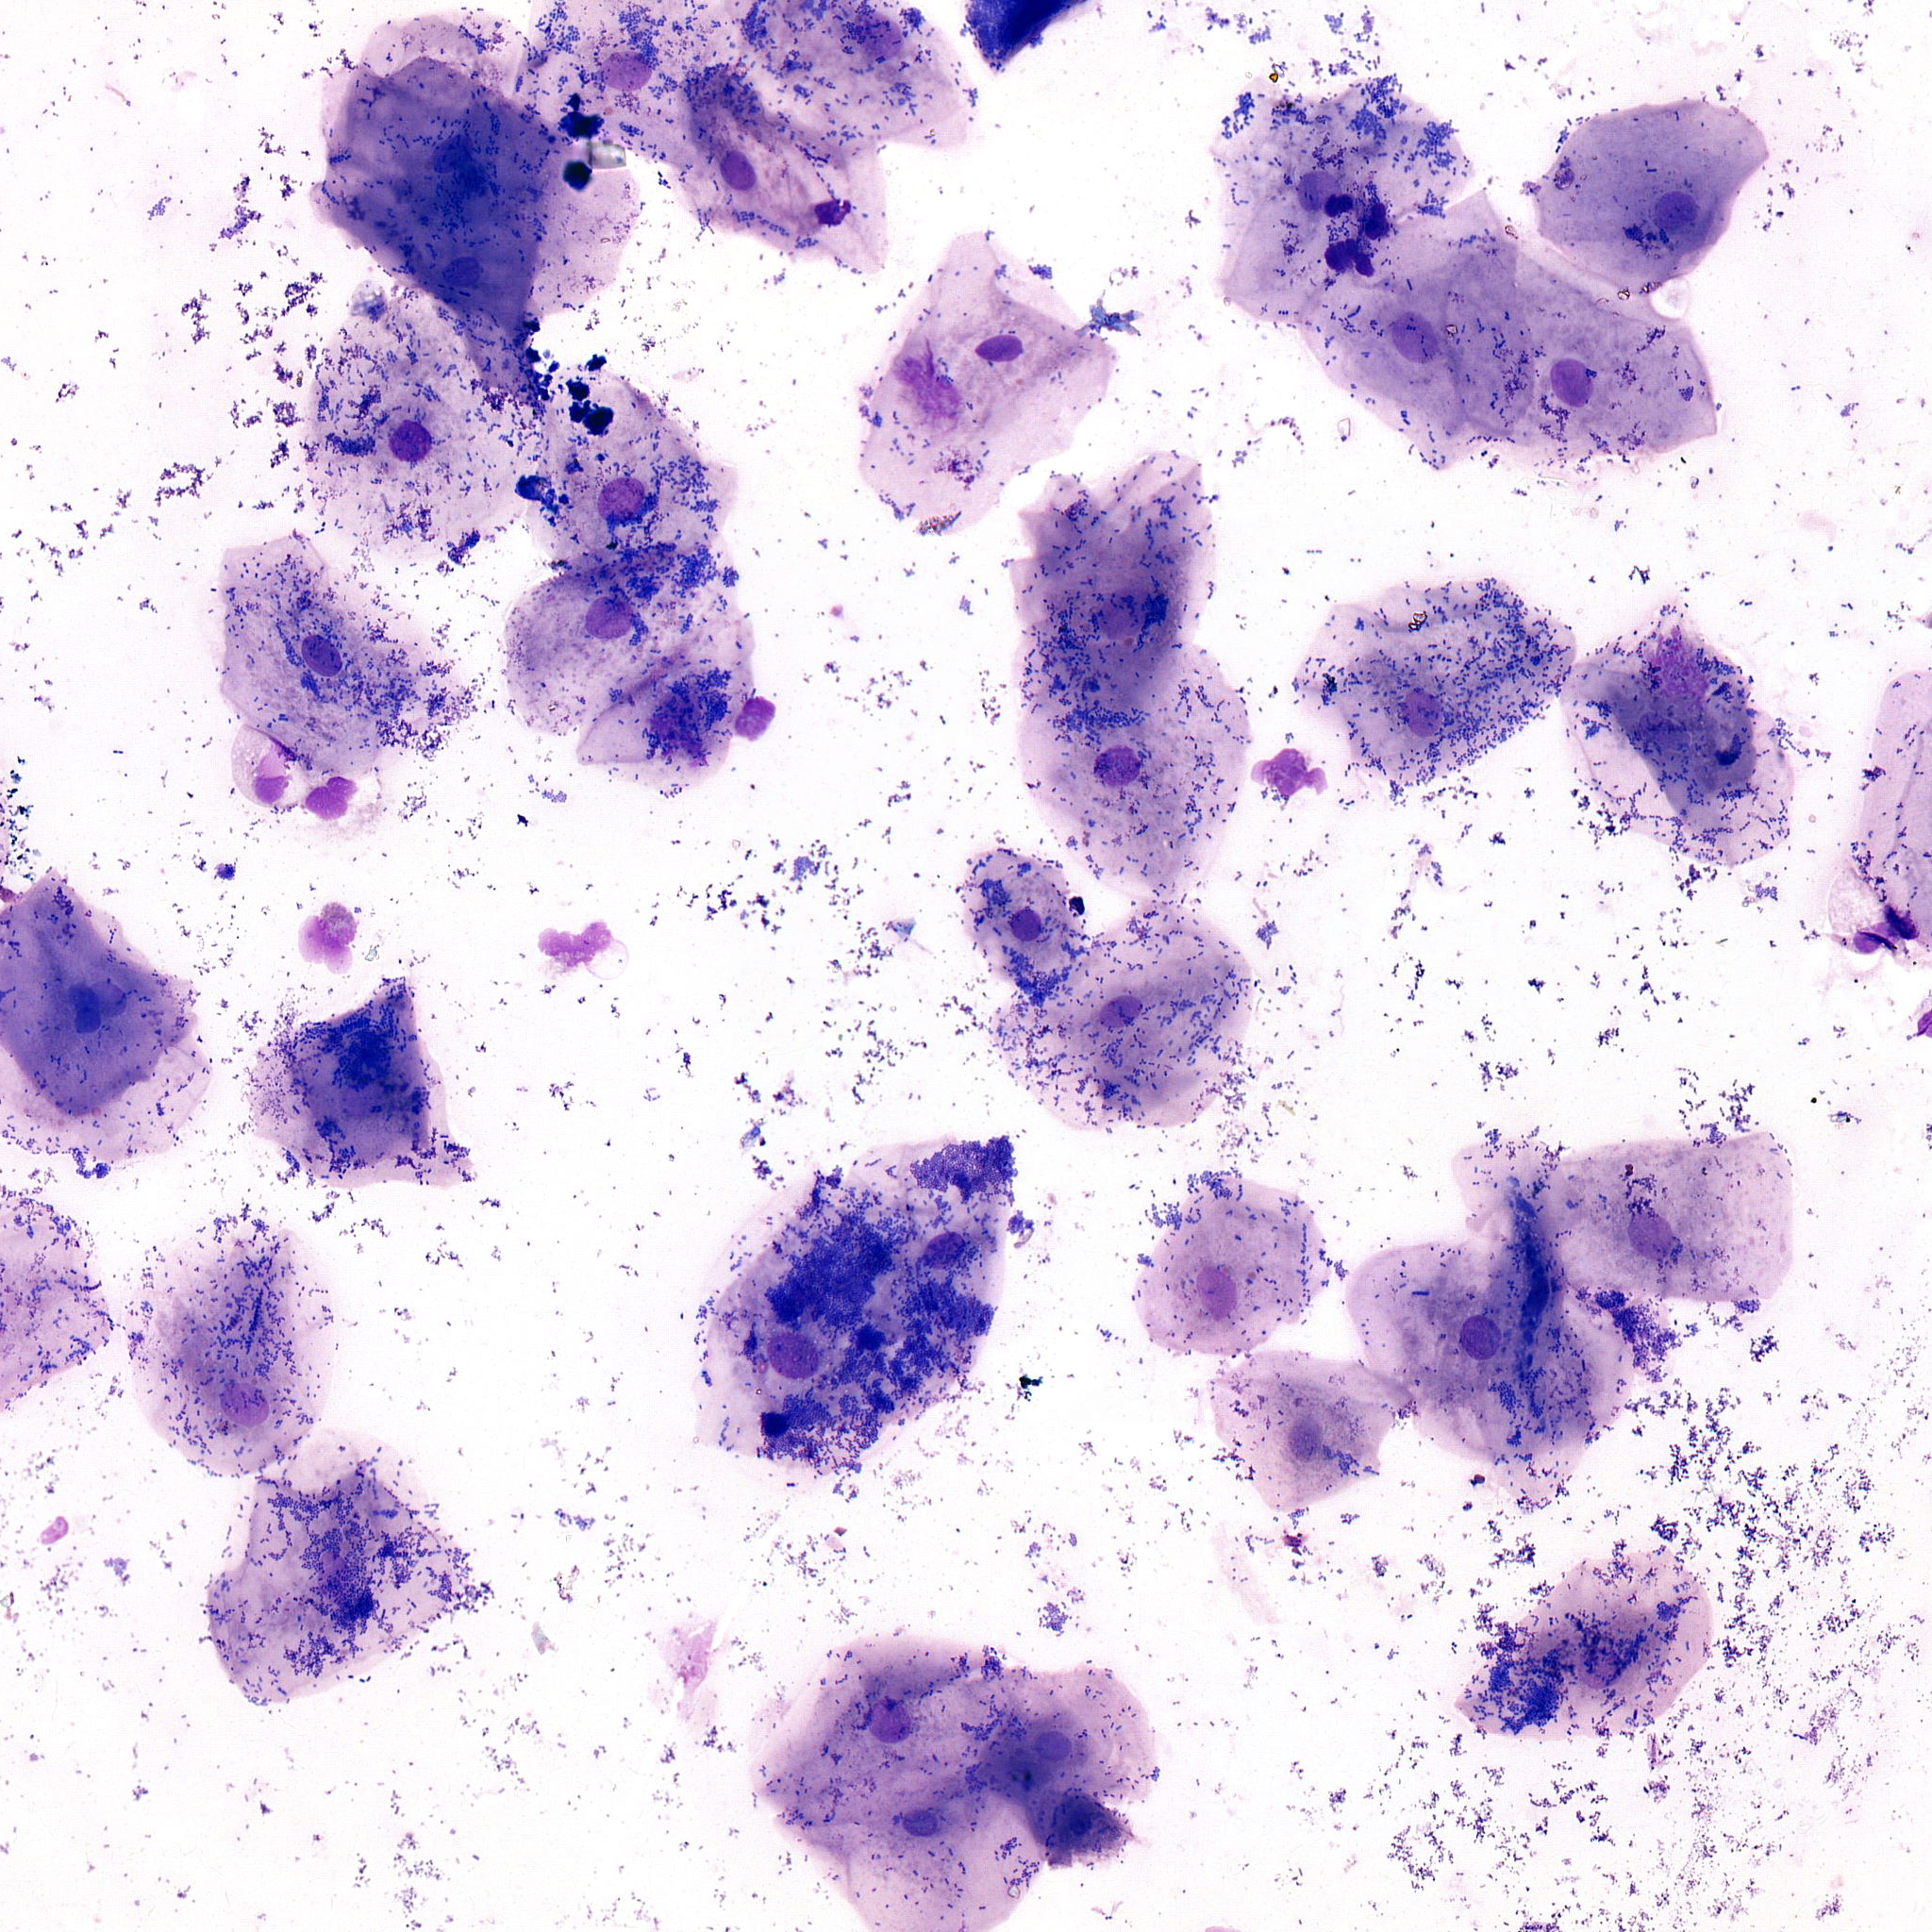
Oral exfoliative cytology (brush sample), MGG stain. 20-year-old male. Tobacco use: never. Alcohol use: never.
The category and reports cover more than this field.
The sample was graded category I on a scale from I to IV: benign squamous cells without atypia.
First report, for the patient: Normal.
Second report, for this slide: Inflammation.
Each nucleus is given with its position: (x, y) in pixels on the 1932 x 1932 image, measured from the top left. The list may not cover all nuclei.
Nuclei: (876, 33); (626, 72); (454, 154); (736, 169); (1316, 190); (1675, 212); (462, 272); (1413, 338); (999, 347); (1572, 382); (410, 441); (624, 498); (607, 616); (321, 655); (1423, 712); (1117, 766); (1024, 924); (109, 999); (1119, 1012); (1650, 1234); (944, 1250); (1216, 1291); (1479, 1337); (792, 1356); (244, 1404); (1305, 1443); (891, 1719); (1053, 1746); (920, 1824)